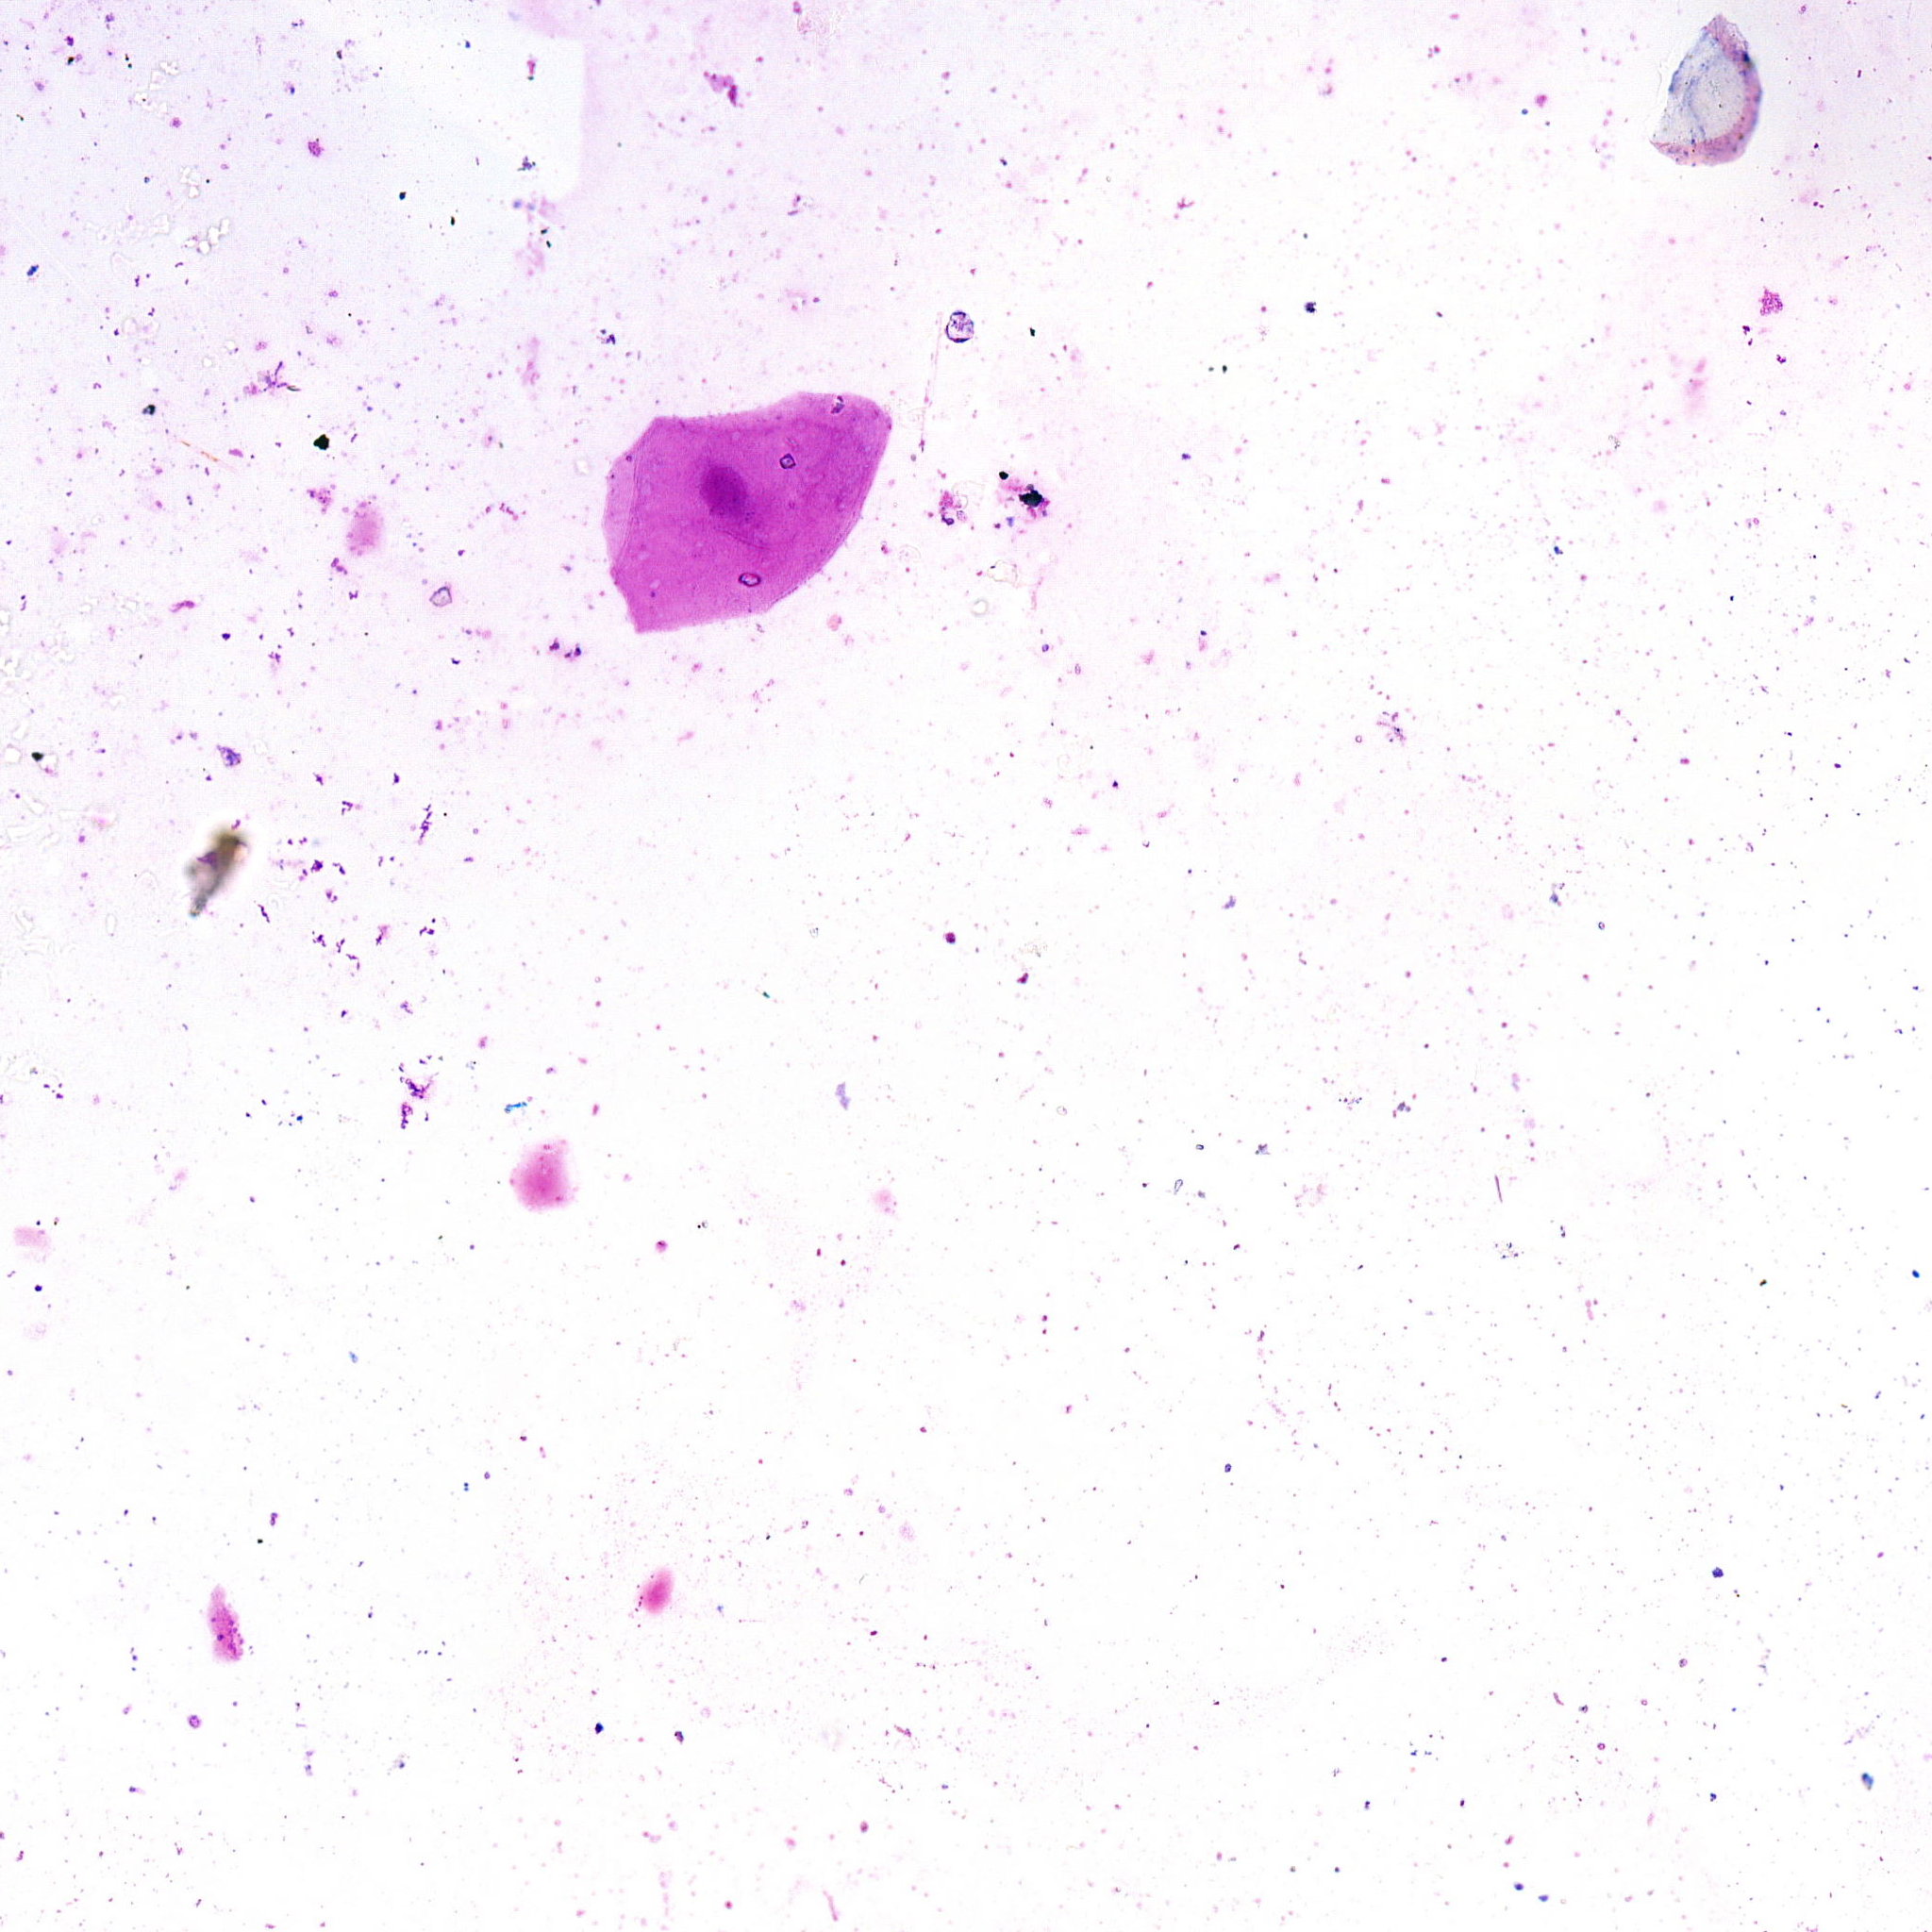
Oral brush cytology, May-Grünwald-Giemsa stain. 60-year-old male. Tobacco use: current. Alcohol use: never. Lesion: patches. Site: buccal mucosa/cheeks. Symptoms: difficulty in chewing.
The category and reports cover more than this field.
Cytological category of the sample: I of IV, normal or benign squamous epithelial cells, no cytological atypia.
Patient's initial cytology report: Normal.
Review of this slide: NILM.
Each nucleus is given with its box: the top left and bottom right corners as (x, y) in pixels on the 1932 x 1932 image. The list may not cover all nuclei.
Nucleus at (701, 467), (748, 519)